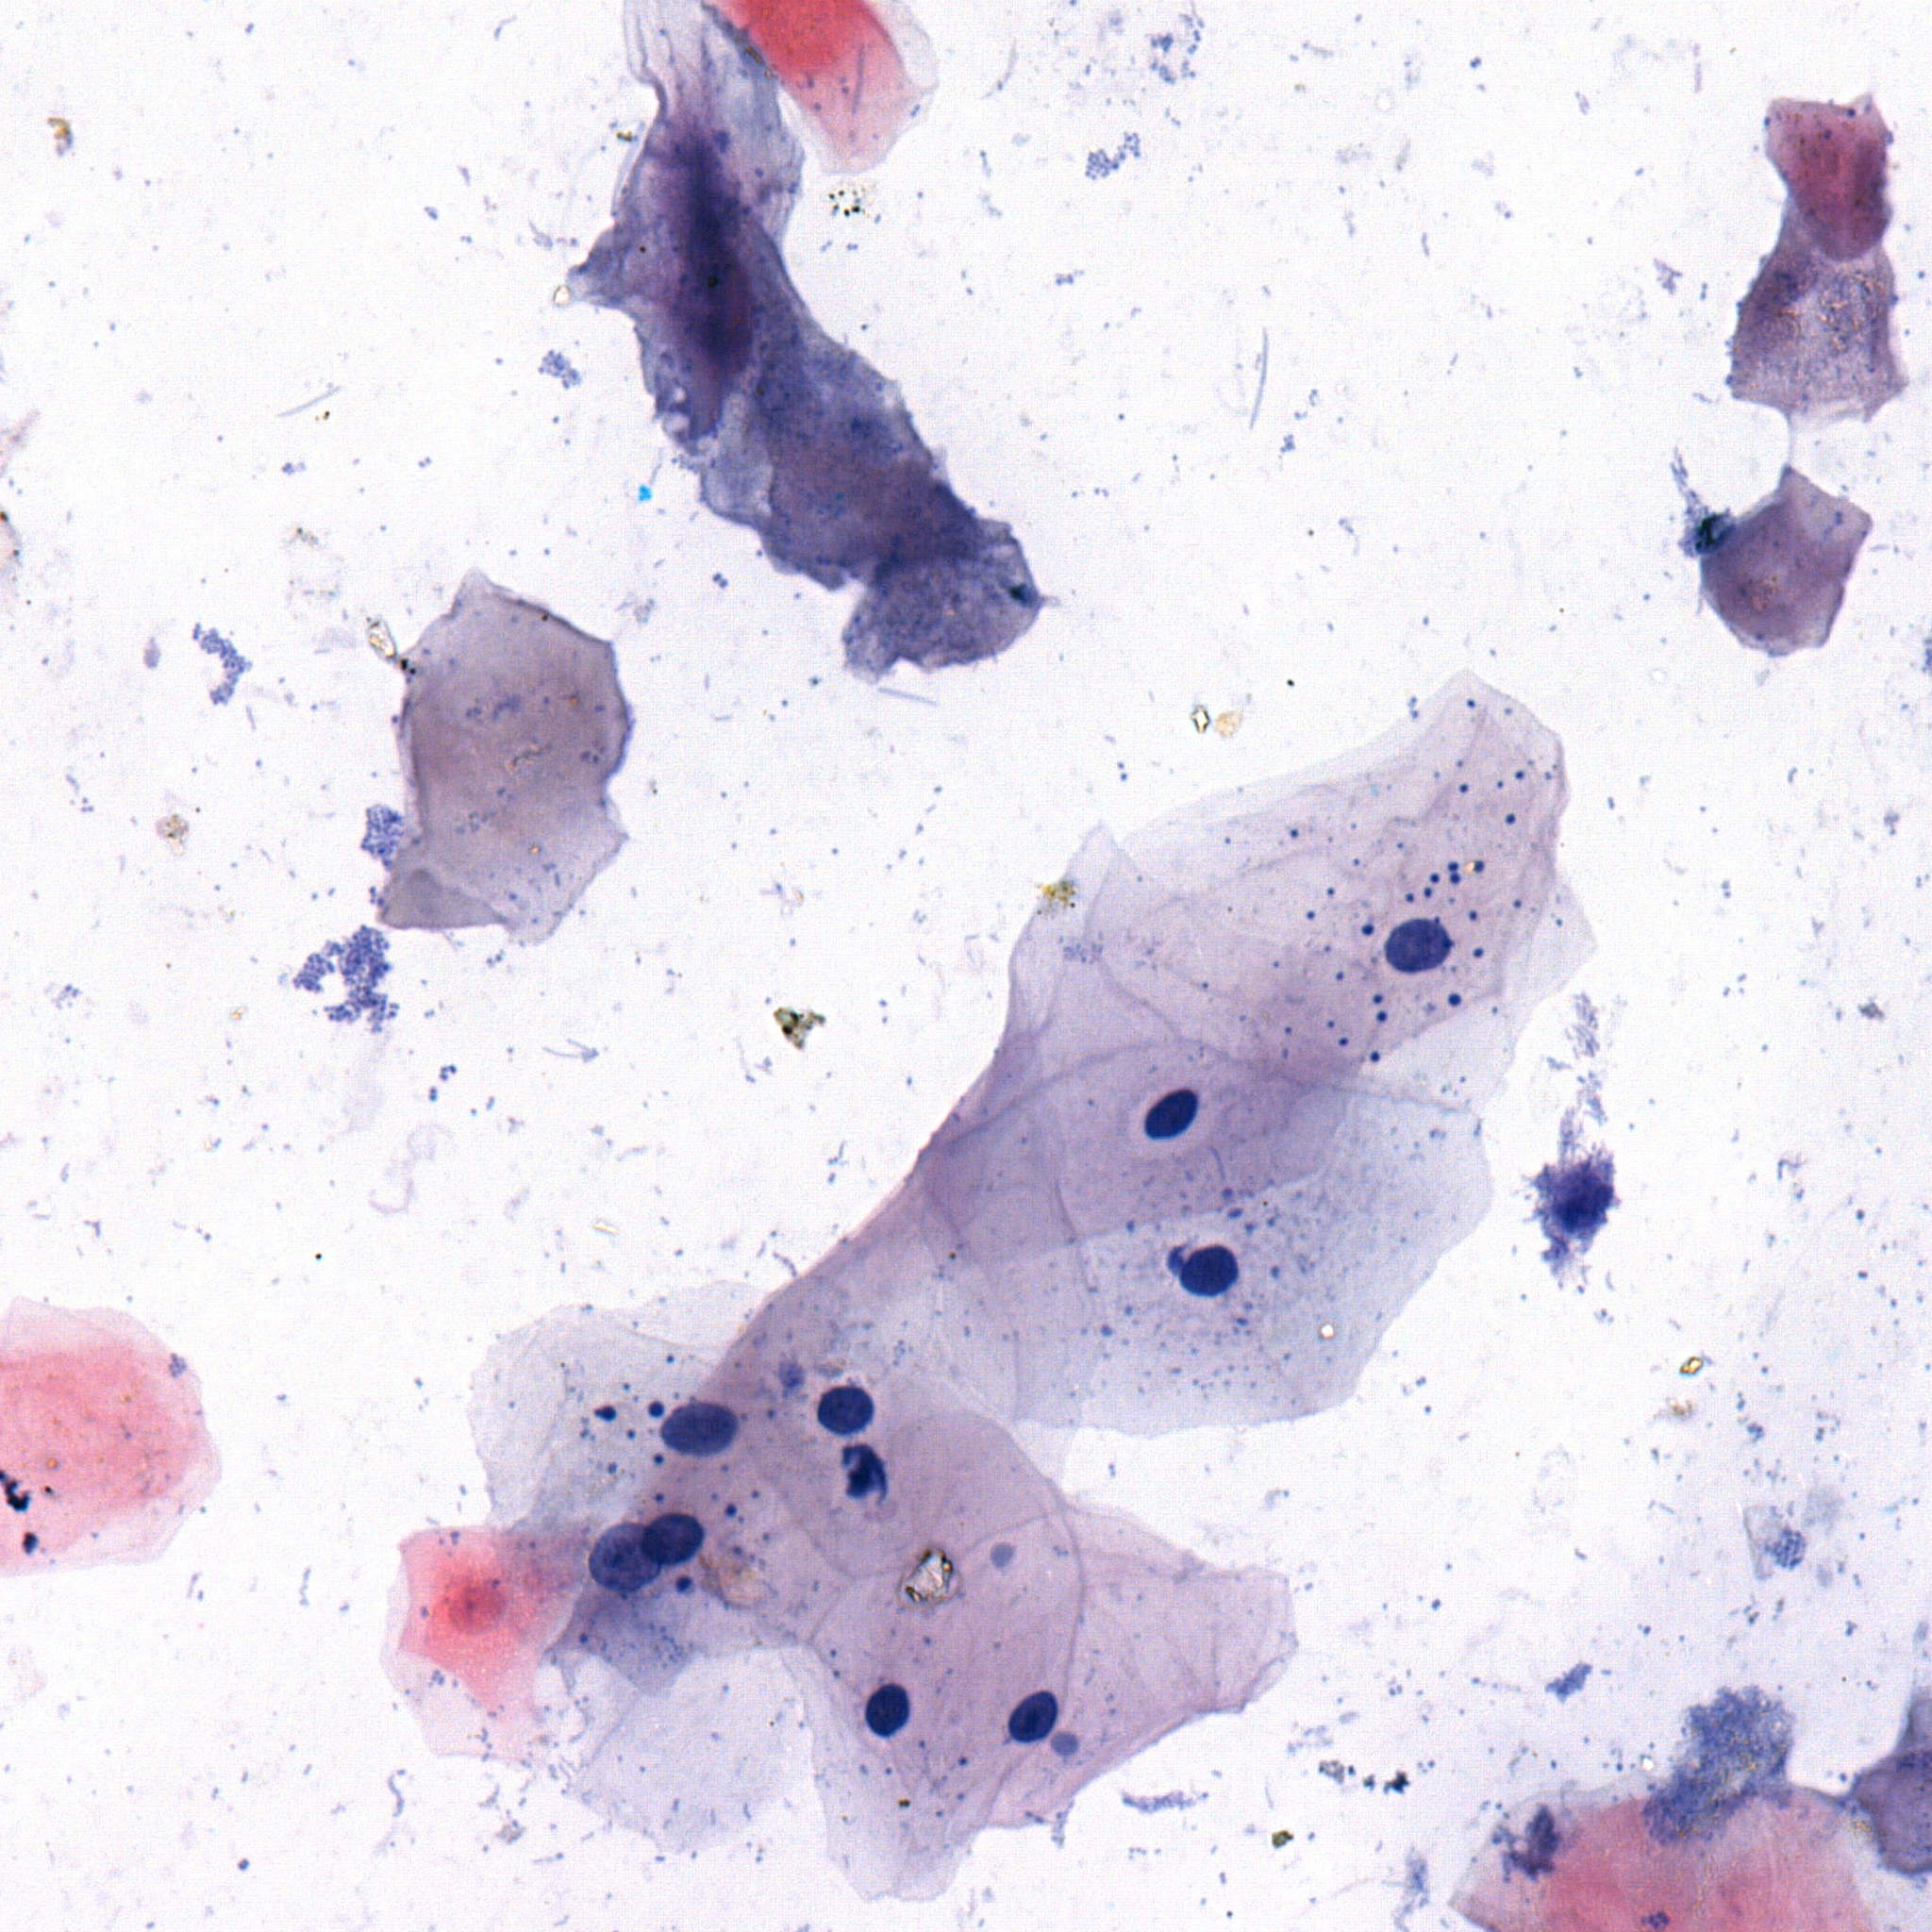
Oral exfoliative cytology (brush sample), Papanicolaou stain.
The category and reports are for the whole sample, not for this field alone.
Cytological category of the sample: I of IV, benign squamous cells without atypia.
Patient's initial cytology report: Normal.
Review of this slide: NILM.
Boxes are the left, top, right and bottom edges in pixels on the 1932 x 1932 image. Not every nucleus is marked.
Nuclei: left=1384, top=917, right=1452, bottom=973; left=1142, top=1089, right=1199, bottom=1141; left=1179, top=1243, right=1239, bottom=1297; left=817, top=1383, right=874, bottom=1435; left=659, top=1400, right=738, bottom=1457; left=640, top=1513, right=704, bottom=1569; left=592, top=1522, right=656, bottom=1590; left=864, top=1682, right=910, bottom=1738; left=1008, top=1690, right=1058, bottom=1742